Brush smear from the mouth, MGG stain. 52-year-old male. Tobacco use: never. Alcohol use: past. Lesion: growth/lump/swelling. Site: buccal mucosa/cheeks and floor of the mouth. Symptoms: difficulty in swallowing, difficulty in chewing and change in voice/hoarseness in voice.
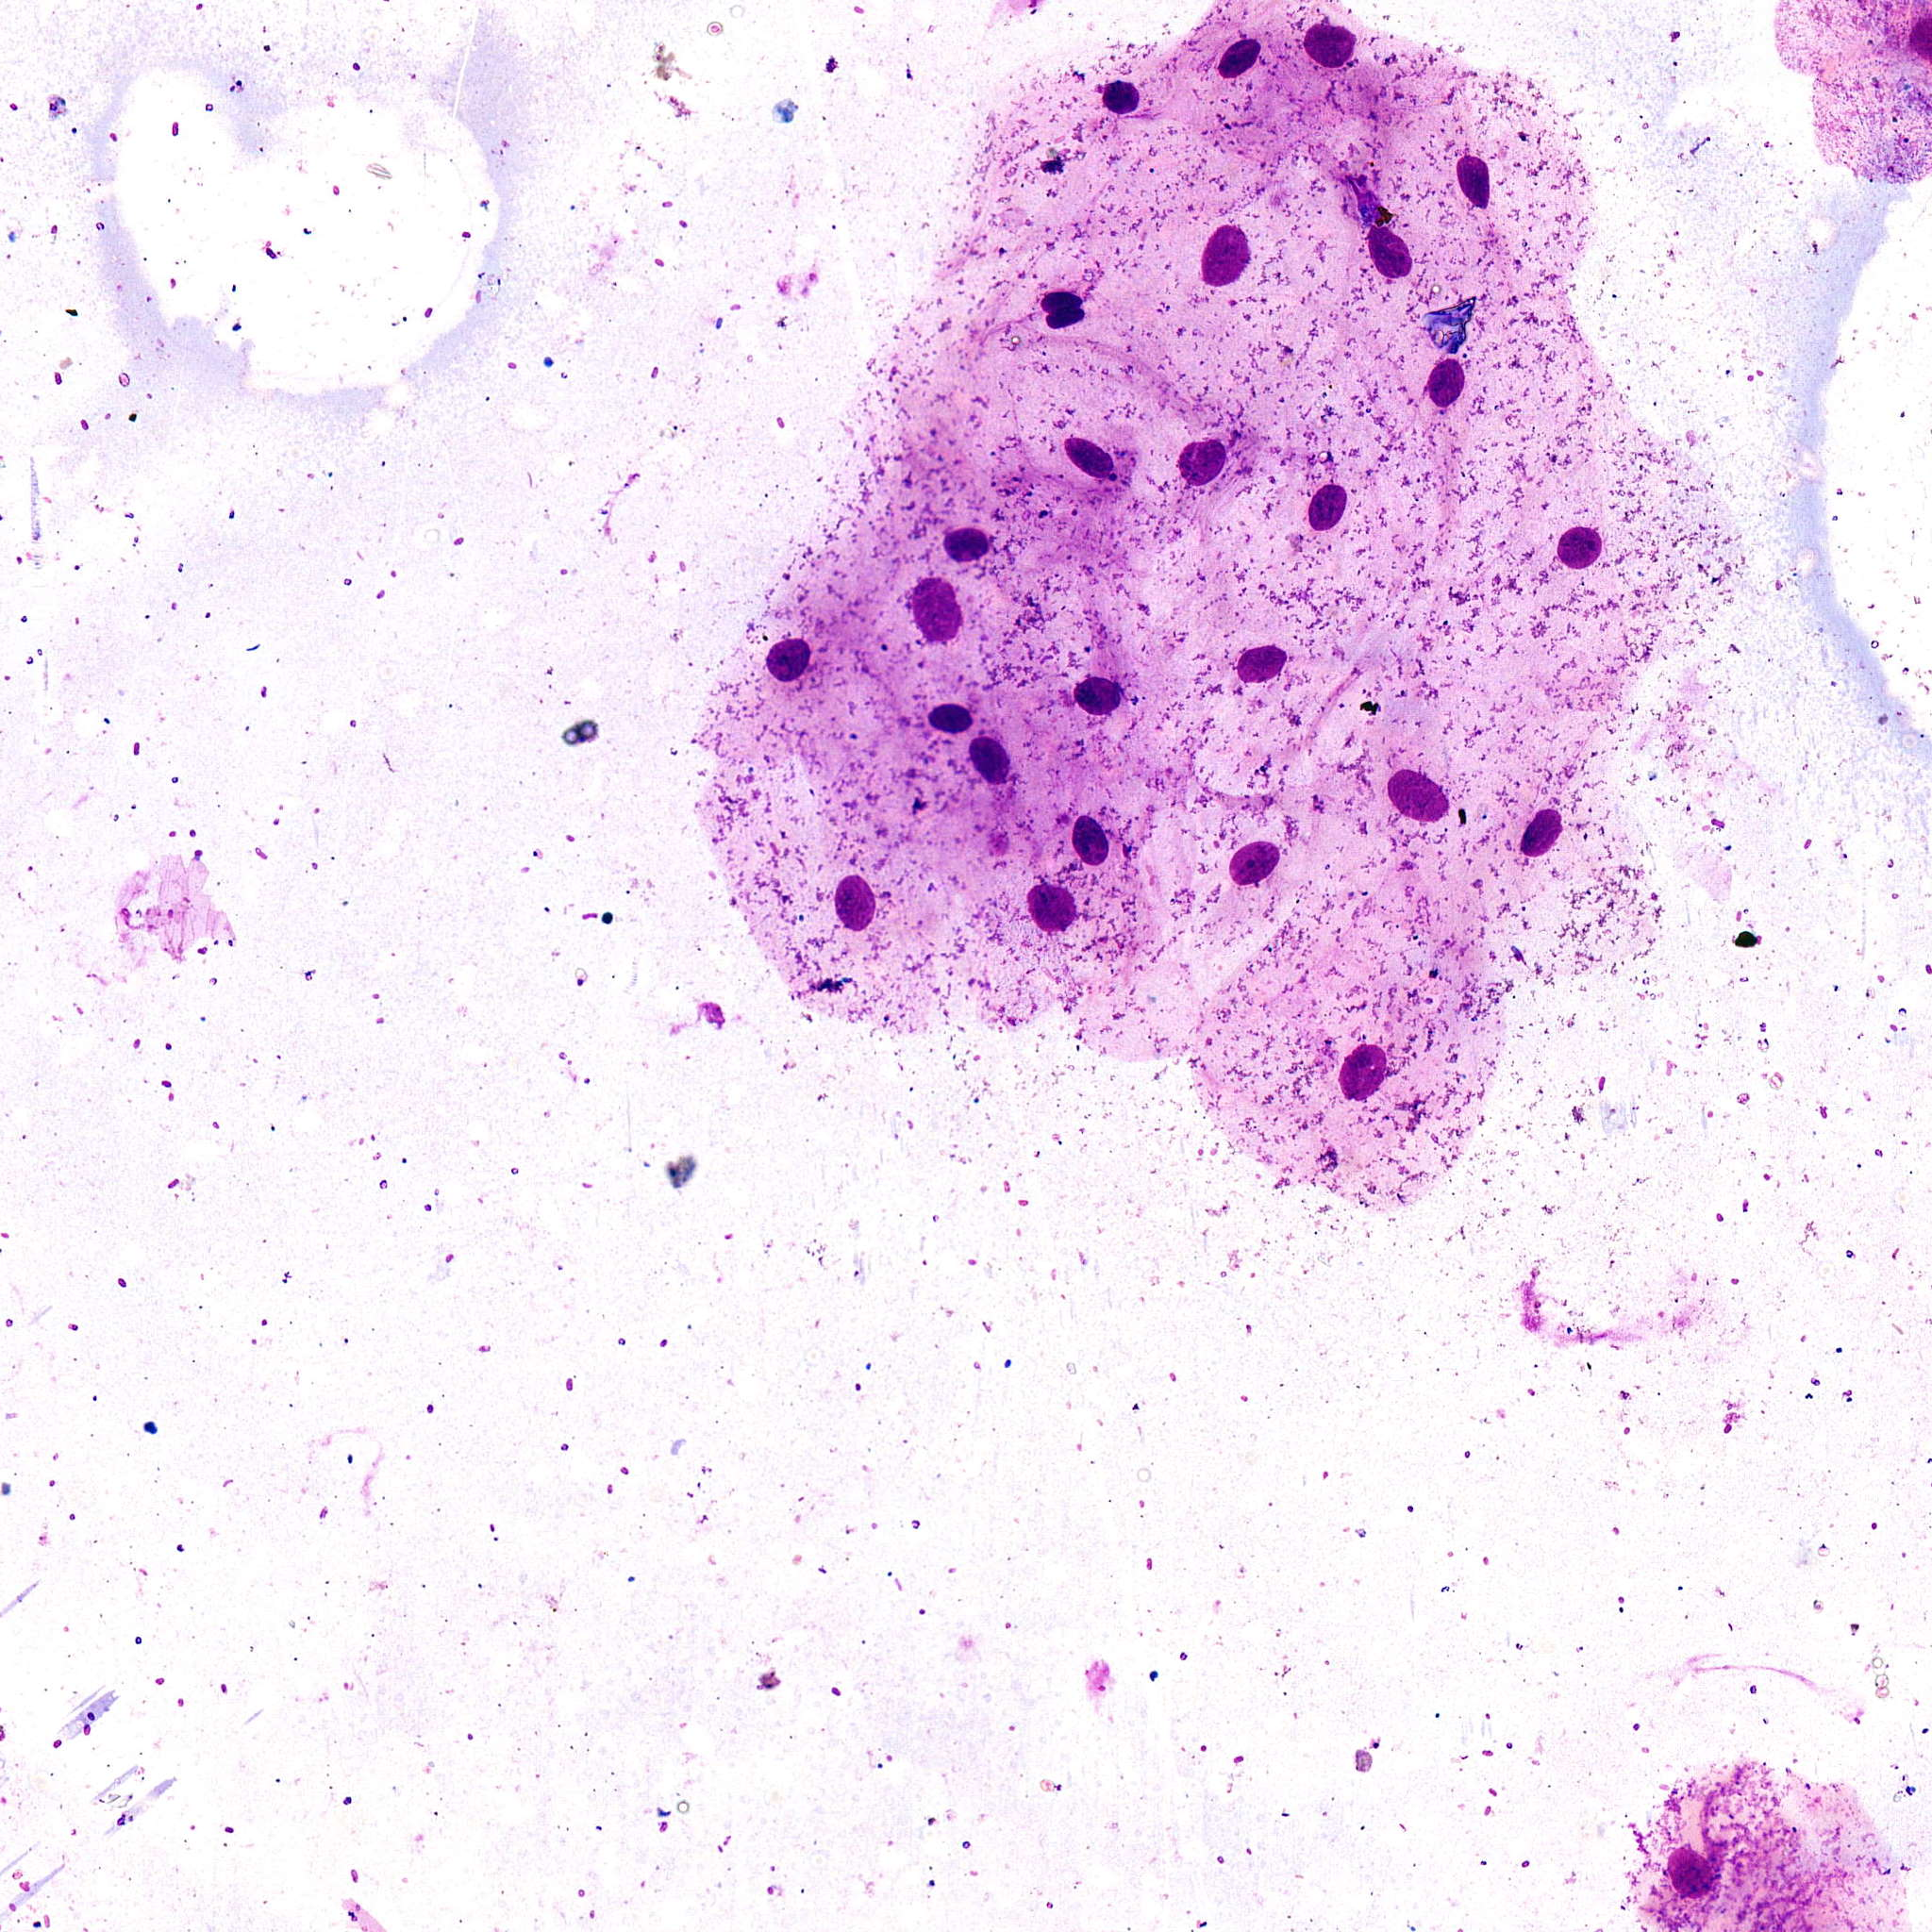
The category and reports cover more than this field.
The sample was graded category I on a scale from I to IV: benign squamous cells without atypia.
First report, for the patient: Normal.
Second report, for this slide: NILM.
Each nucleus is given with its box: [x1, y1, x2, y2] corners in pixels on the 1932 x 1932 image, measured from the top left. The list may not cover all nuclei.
Nuclei: [1909, 19, 1932, 62]; [1306, 25, 1355, 69]; [1217, 37, 1260, 78]; [1101, 79, 1140, 115]; [1456, 156, 1489, 208]; [1367, 227, 1413, 277]; [1203, 225, 1247, 286]; [1424, 357, 1465, 410]; [1063, 436, 1116, 480]; [1178, 442, 1226, 486]; [1307, 482, 1348, 531]; [942, 526, 991, 562]; [1557, 526, 1603, 568]; [913, 579, 961, 641]; [765, 638, 811, 681]; [1236, 645, 1286, 683]; [1074, 679, 1120, 715]; [927, 703, 972, 733]; [968, 734, 1010, 783]; [1389, 769, 1448, 823]; [1521, 810, 1561, 857]; [1071, 815, 1109, 865]; [1230, 841, 1280, 886]; [835, 875, 874, 930]; [1027, 885, 1075, 931]; [1341, 1042, 1386, 1099]; [1669, 1850, 1713, 1898]